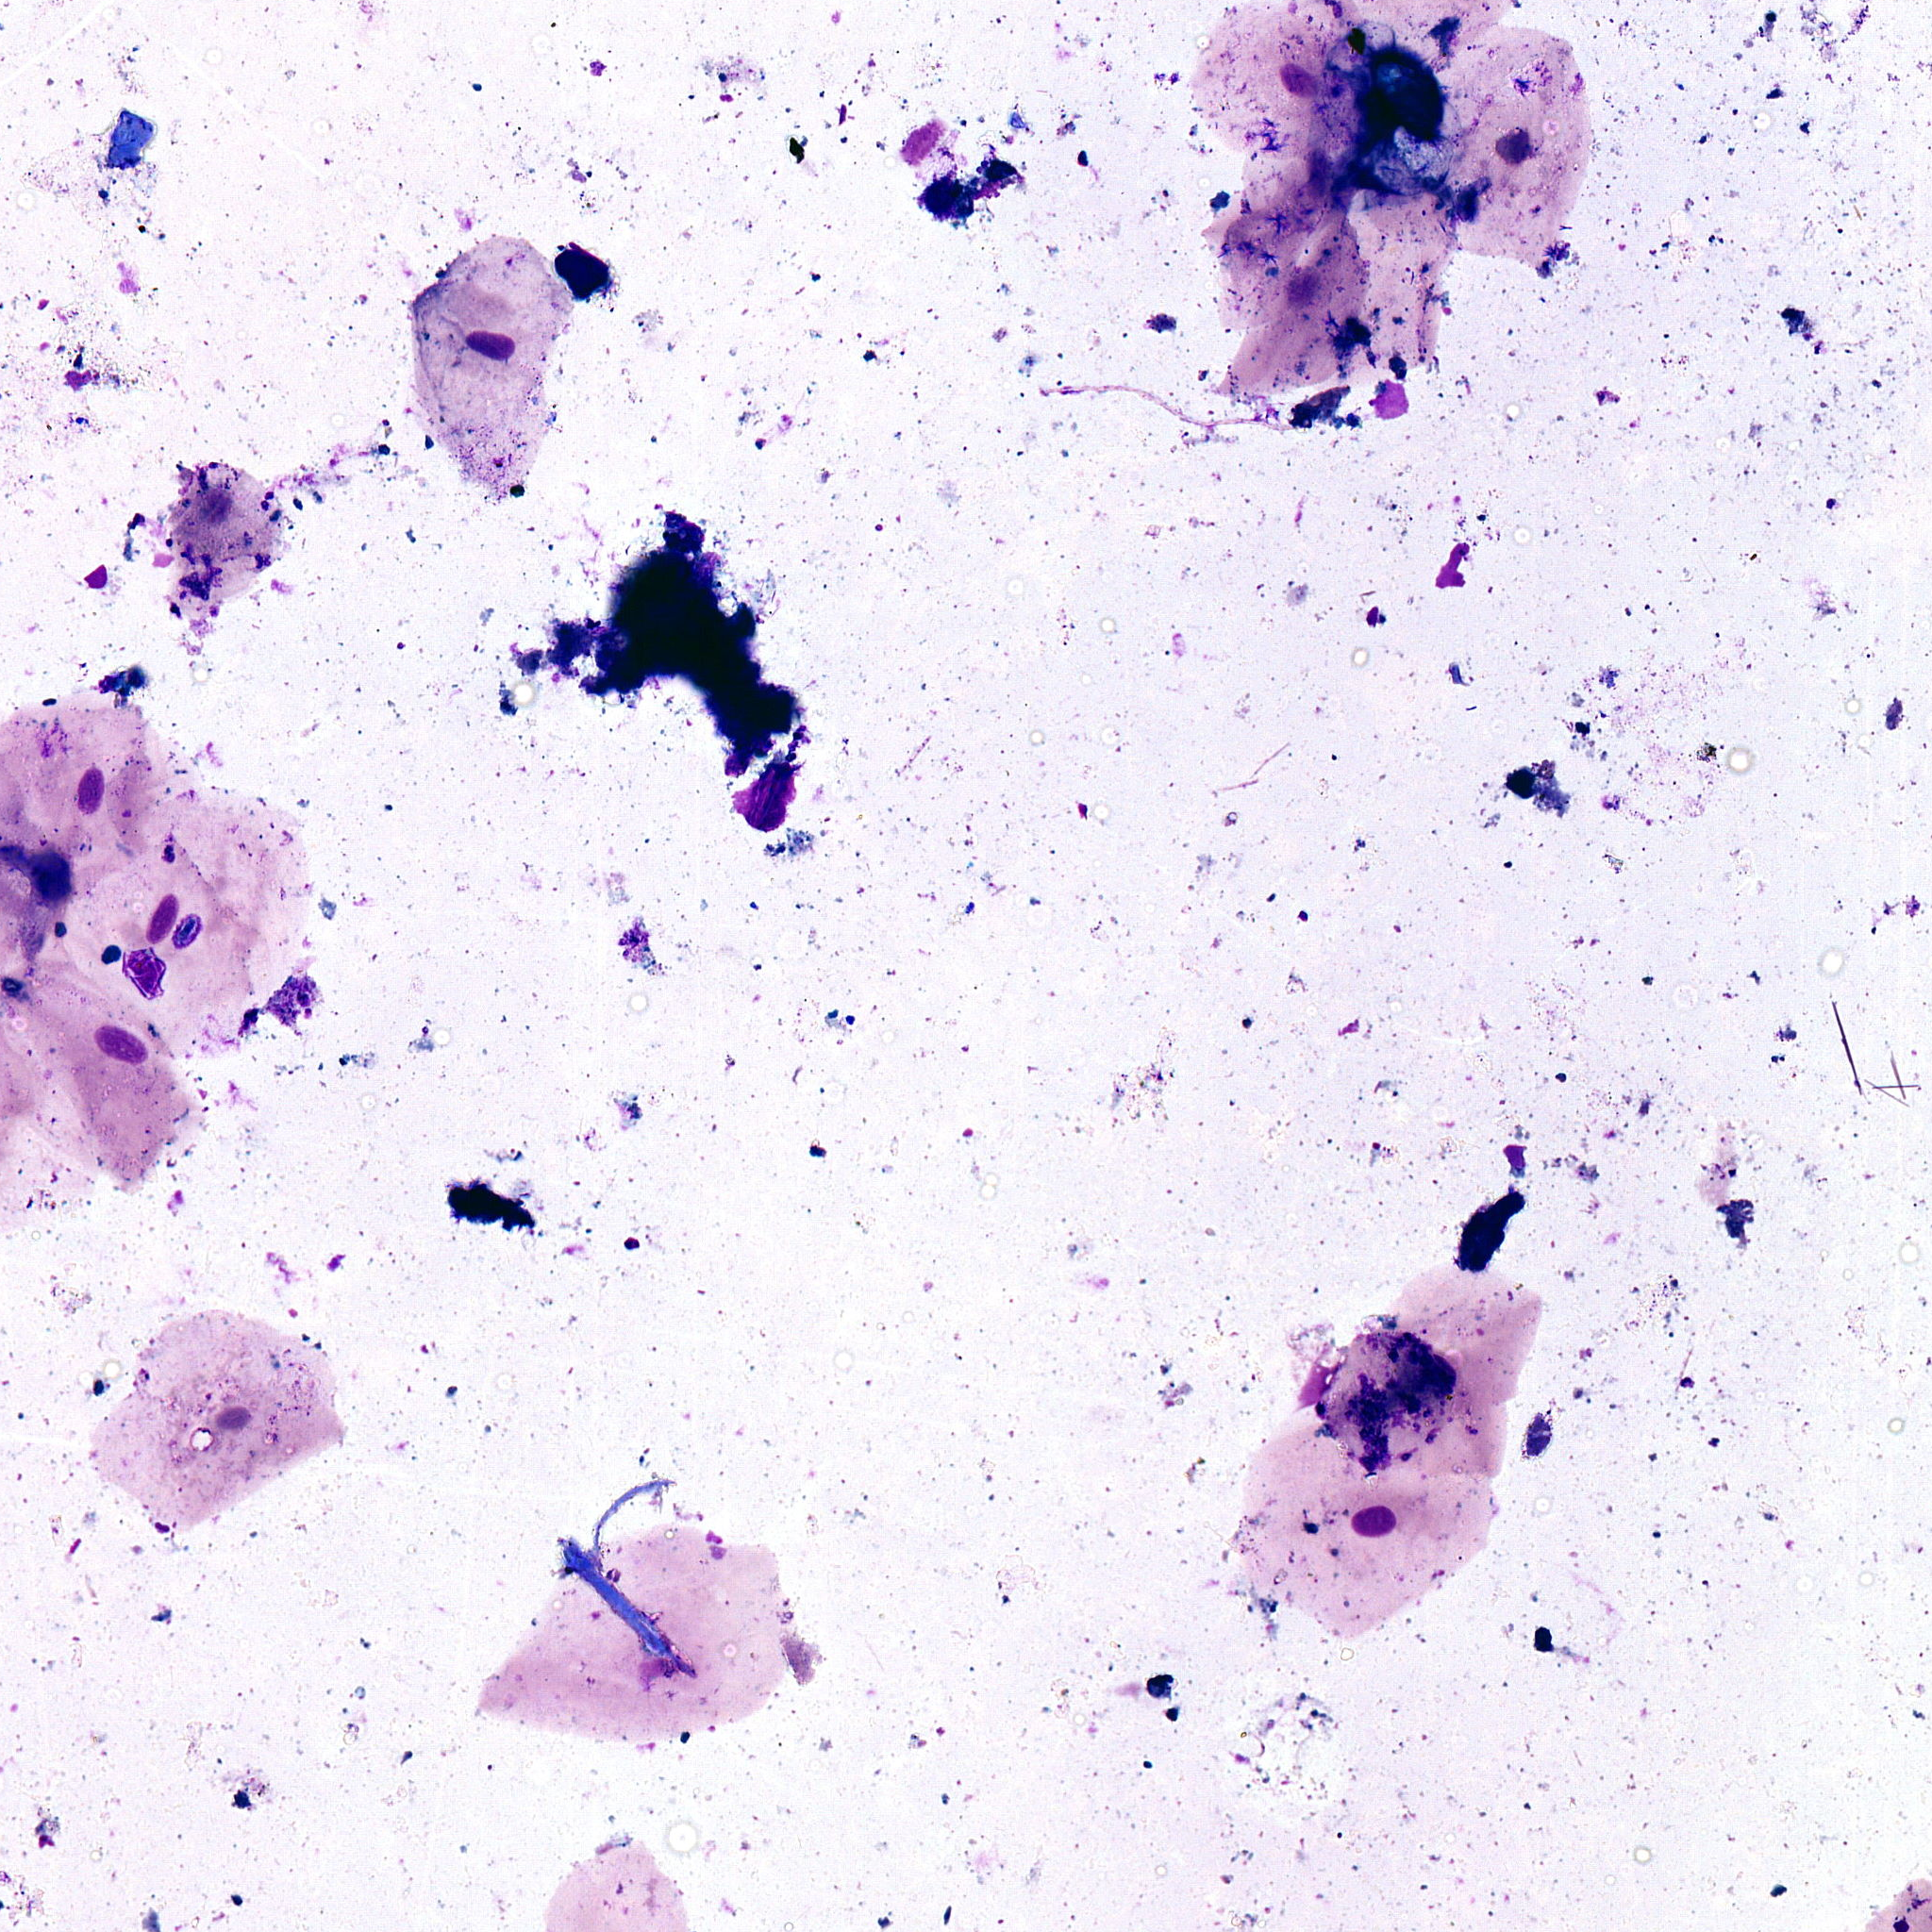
Brush smear from the mouth, May-Grünwald-Giemsa stain.
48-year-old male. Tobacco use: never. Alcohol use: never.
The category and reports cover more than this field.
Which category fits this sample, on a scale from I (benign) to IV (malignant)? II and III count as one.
Category I: benign squamous cells without atypia.
First report, for the patient: Normal.
Second report, for this slide: NILM.
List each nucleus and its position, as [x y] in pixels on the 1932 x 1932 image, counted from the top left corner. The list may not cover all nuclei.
Nuclei: [1299 83]; [1513 146]; [1301 288]; [490 344]; [215 507]; [92 791]; [163 918]; [120 1044]; [234 1418]; [1374 1522]; [654 1669]